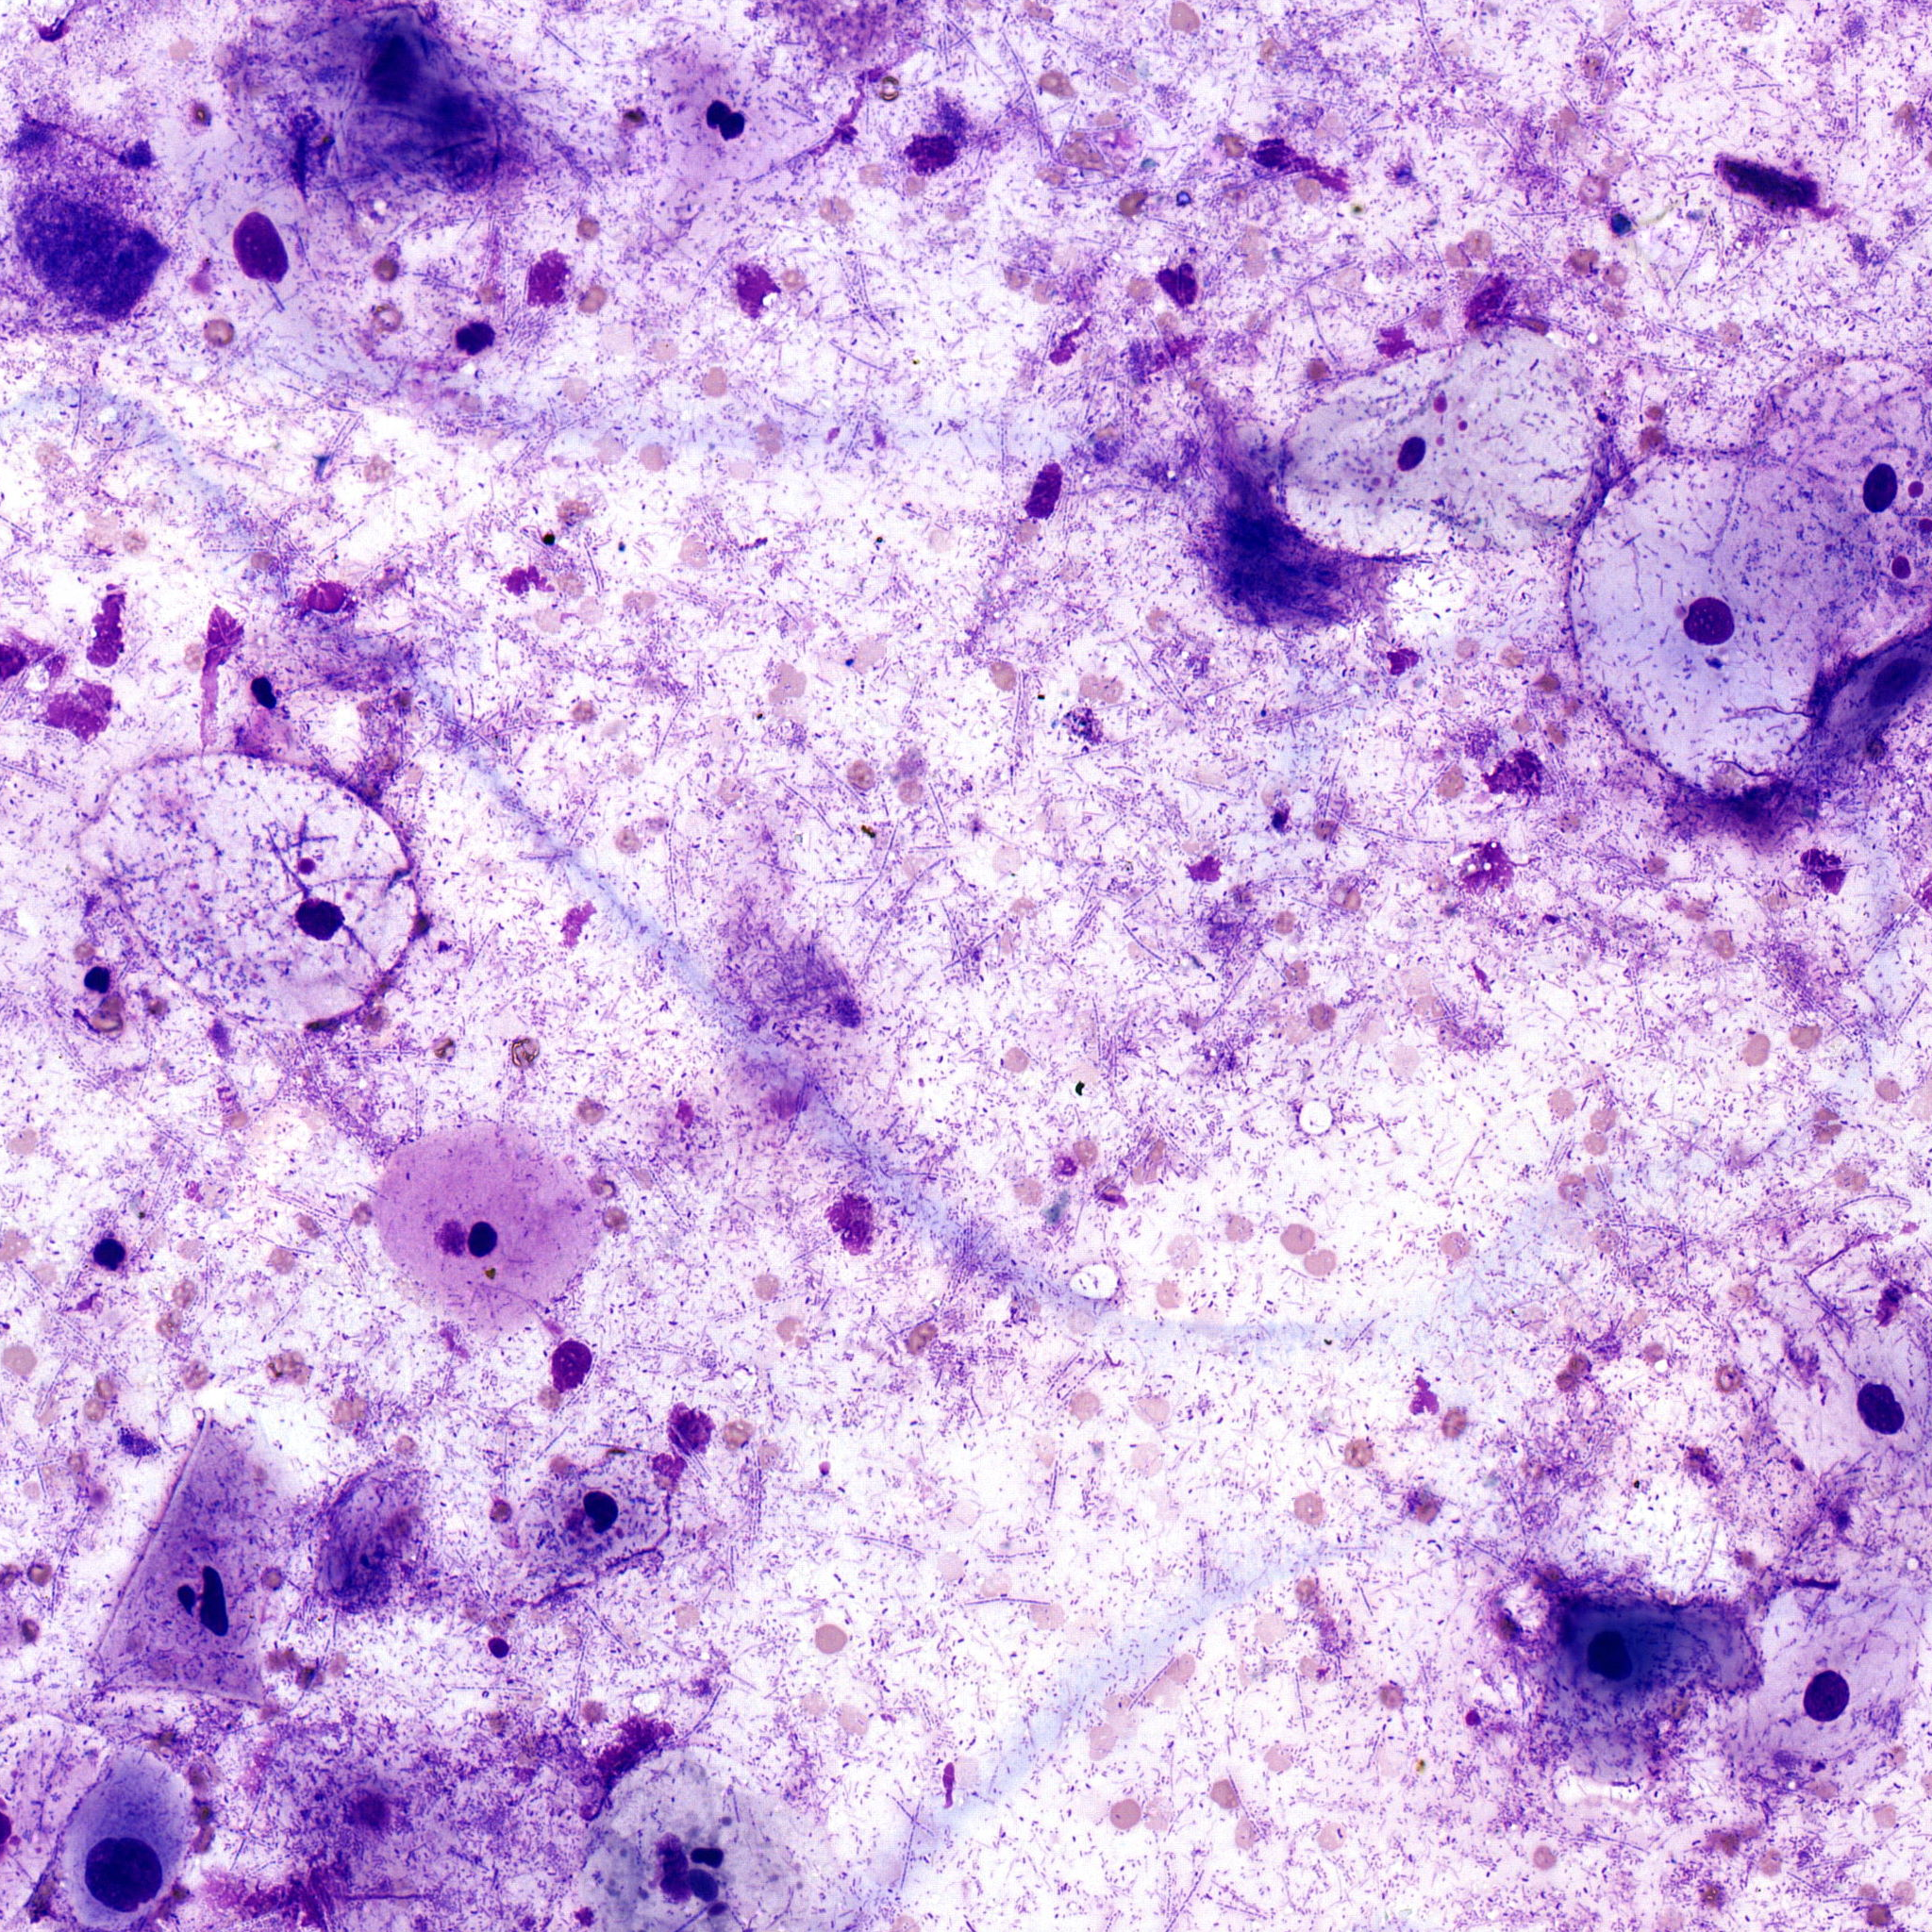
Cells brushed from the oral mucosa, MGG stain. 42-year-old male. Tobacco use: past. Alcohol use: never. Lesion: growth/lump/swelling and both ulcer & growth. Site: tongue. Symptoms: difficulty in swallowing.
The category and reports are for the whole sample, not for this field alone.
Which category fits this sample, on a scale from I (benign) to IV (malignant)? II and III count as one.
Category IV: malignant cells.
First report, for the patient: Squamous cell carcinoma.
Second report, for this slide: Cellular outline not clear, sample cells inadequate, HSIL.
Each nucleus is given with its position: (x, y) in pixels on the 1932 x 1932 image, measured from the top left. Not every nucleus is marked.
Nuclei: (394, 68); (260, 247); (1411, 453); (1880, 487); (1708, 621); (321, 919); (483, 1239); (1880, 1408); (601, 1512); (213, 1601); (1609, 1657); (1826, 1695); (123, 1874); (703, 1885)